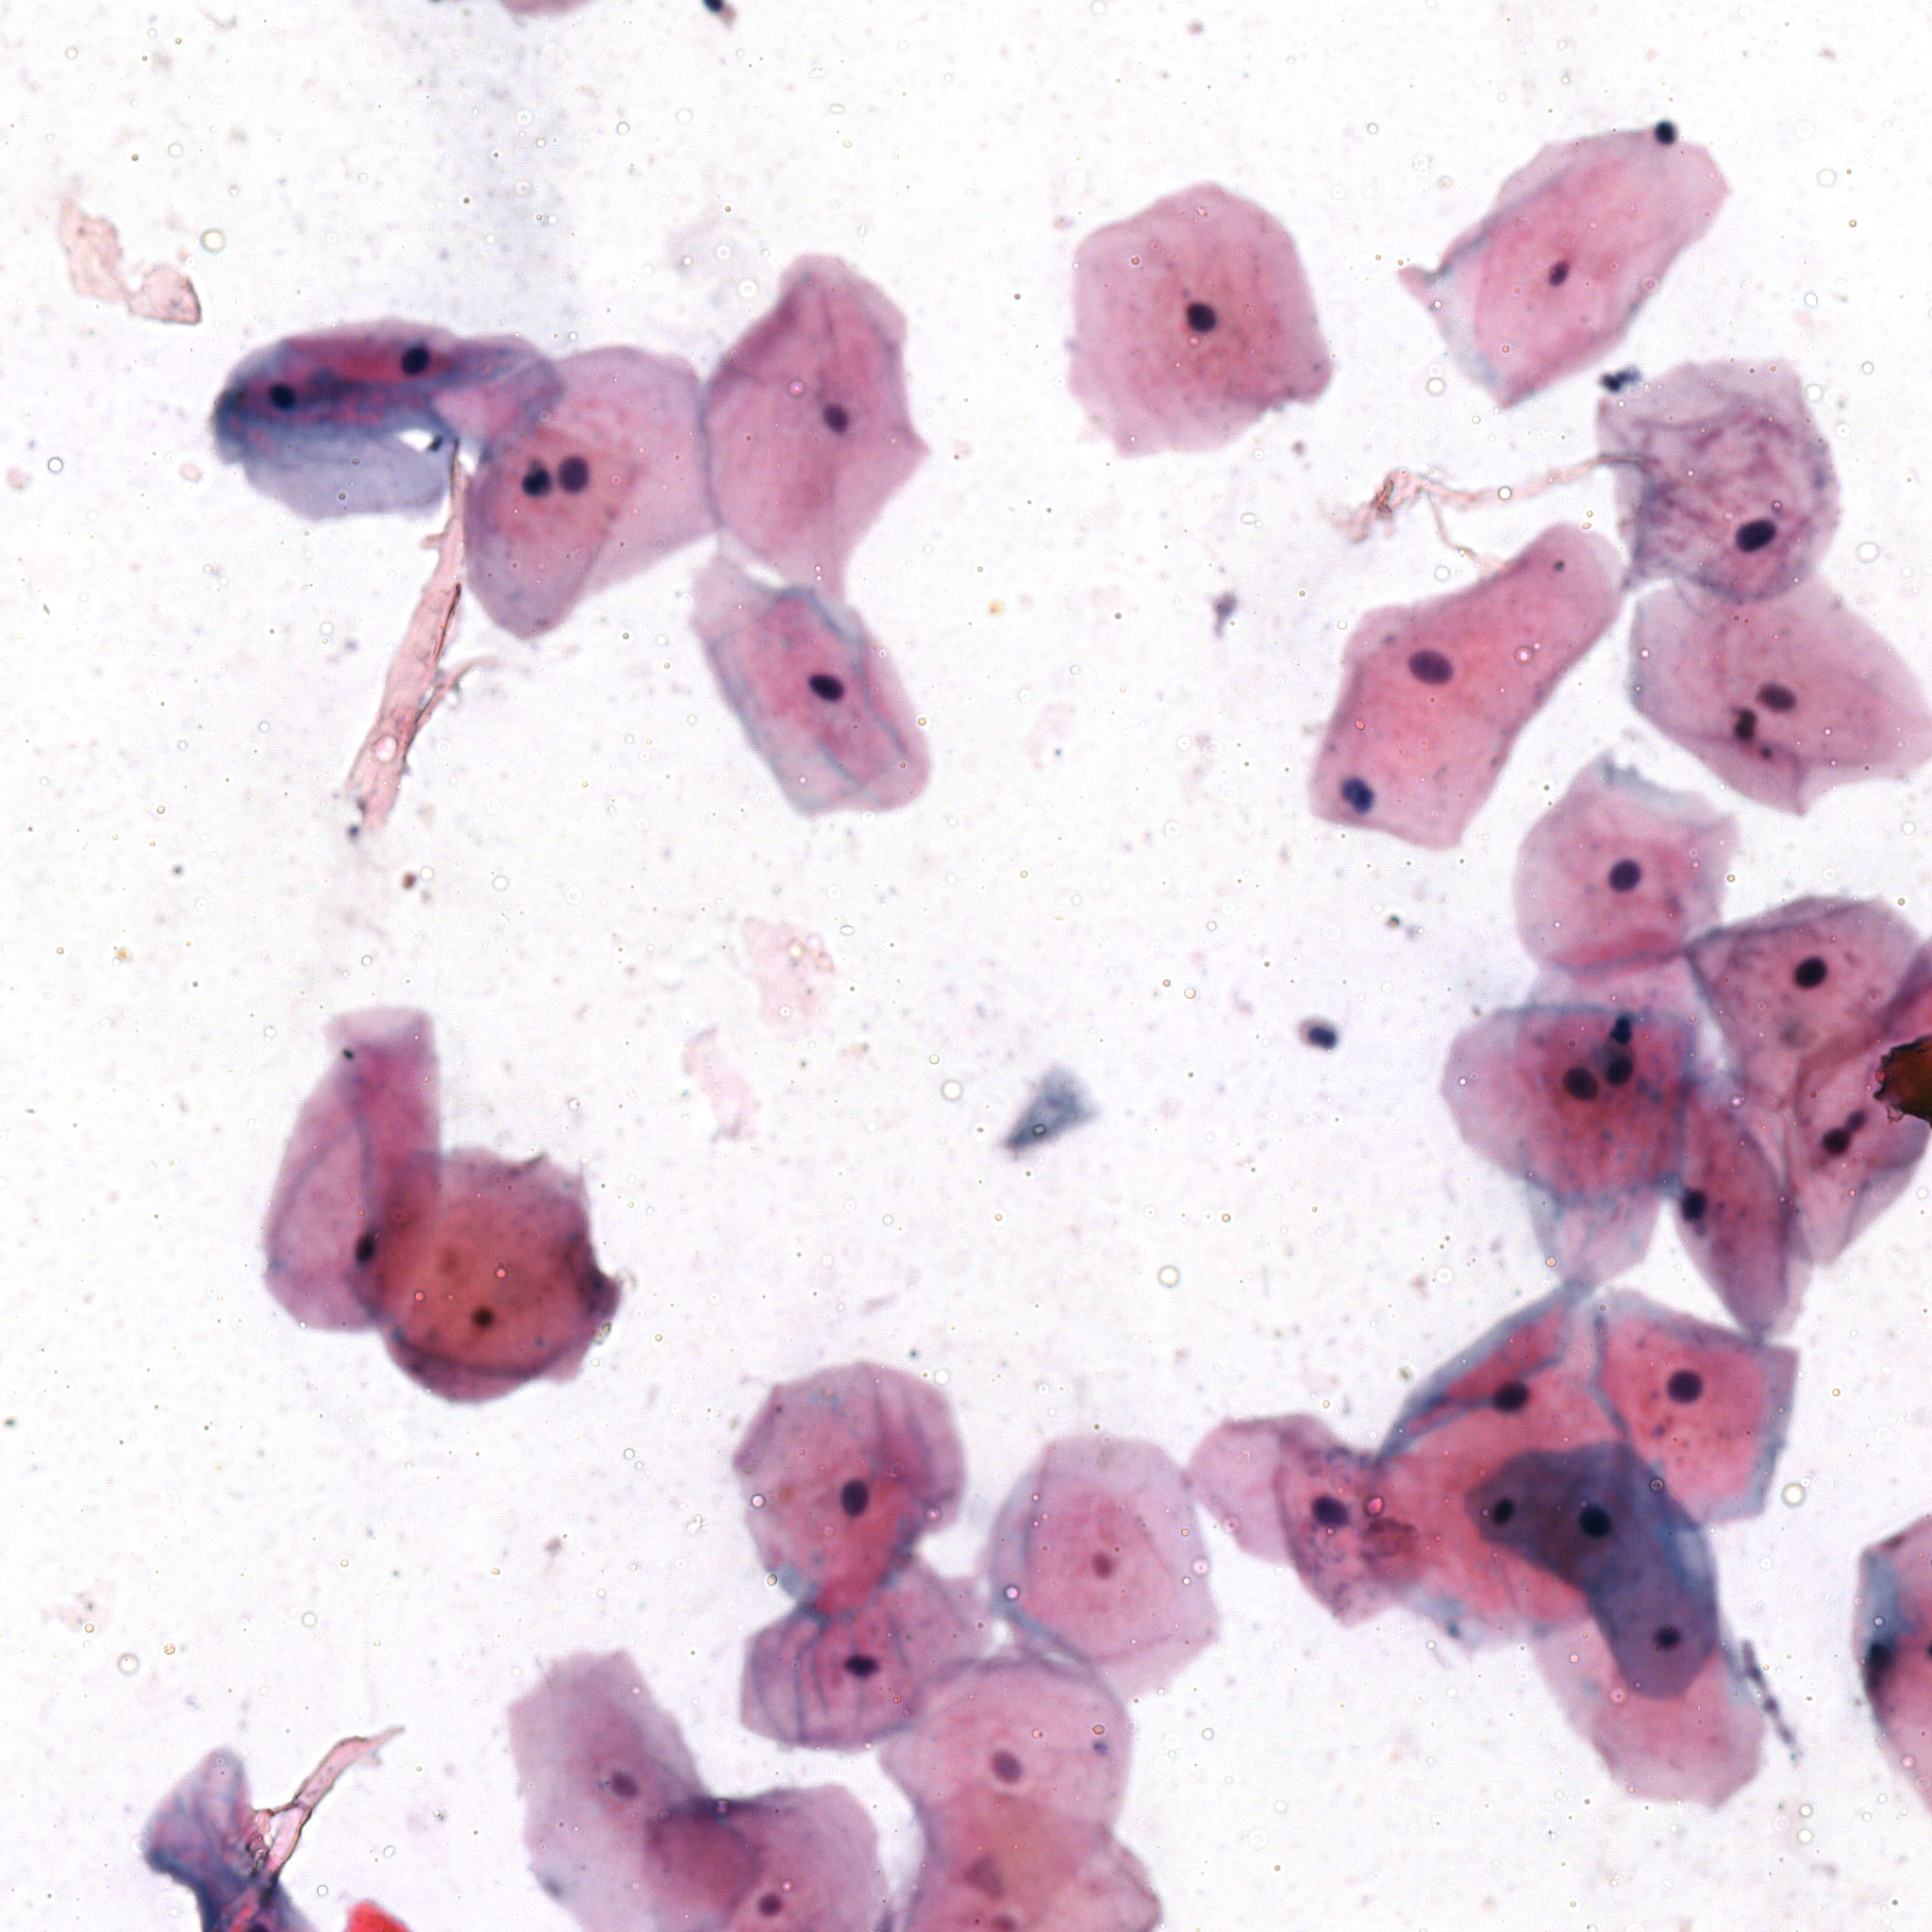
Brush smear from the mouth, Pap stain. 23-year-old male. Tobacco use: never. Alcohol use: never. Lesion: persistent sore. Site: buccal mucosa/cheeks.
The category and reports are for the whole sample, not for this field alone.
Cytological category of the sample: I of IV, normal or benign squamous epithelial cells, no cytological atypia.
First report, for the patient: Normal.
Second report, for this slide: NILM.
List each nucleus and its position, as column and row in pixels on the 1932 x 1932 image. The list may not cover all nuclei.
Nuclei: column 1560, row 272; column 1201, row 318; column 416, row 362; column 282, row 397; column 835, row 418; column 573, row 475; column 1757, row 535; column 1431, row 668; column 827, row 688; column 1778, row 698; column 1624, row 876; column 1811, row 973; column 1619, row 1071; column 1581, row 1083; column 1836, row 1141; column 1693, row 1205; column 365, row 1248; column 483, row 1317; column 1685, row 1386; column 1512, row 1396; column 855, row 1497; column 1504, row 1511; column 1331, row 1512; column 1594, row 1521; column 1102, row 1566; column 1668, row 1638; column 863, row 1666; column 1006, row 1766; column 625, row 1786; column 770, row 1905